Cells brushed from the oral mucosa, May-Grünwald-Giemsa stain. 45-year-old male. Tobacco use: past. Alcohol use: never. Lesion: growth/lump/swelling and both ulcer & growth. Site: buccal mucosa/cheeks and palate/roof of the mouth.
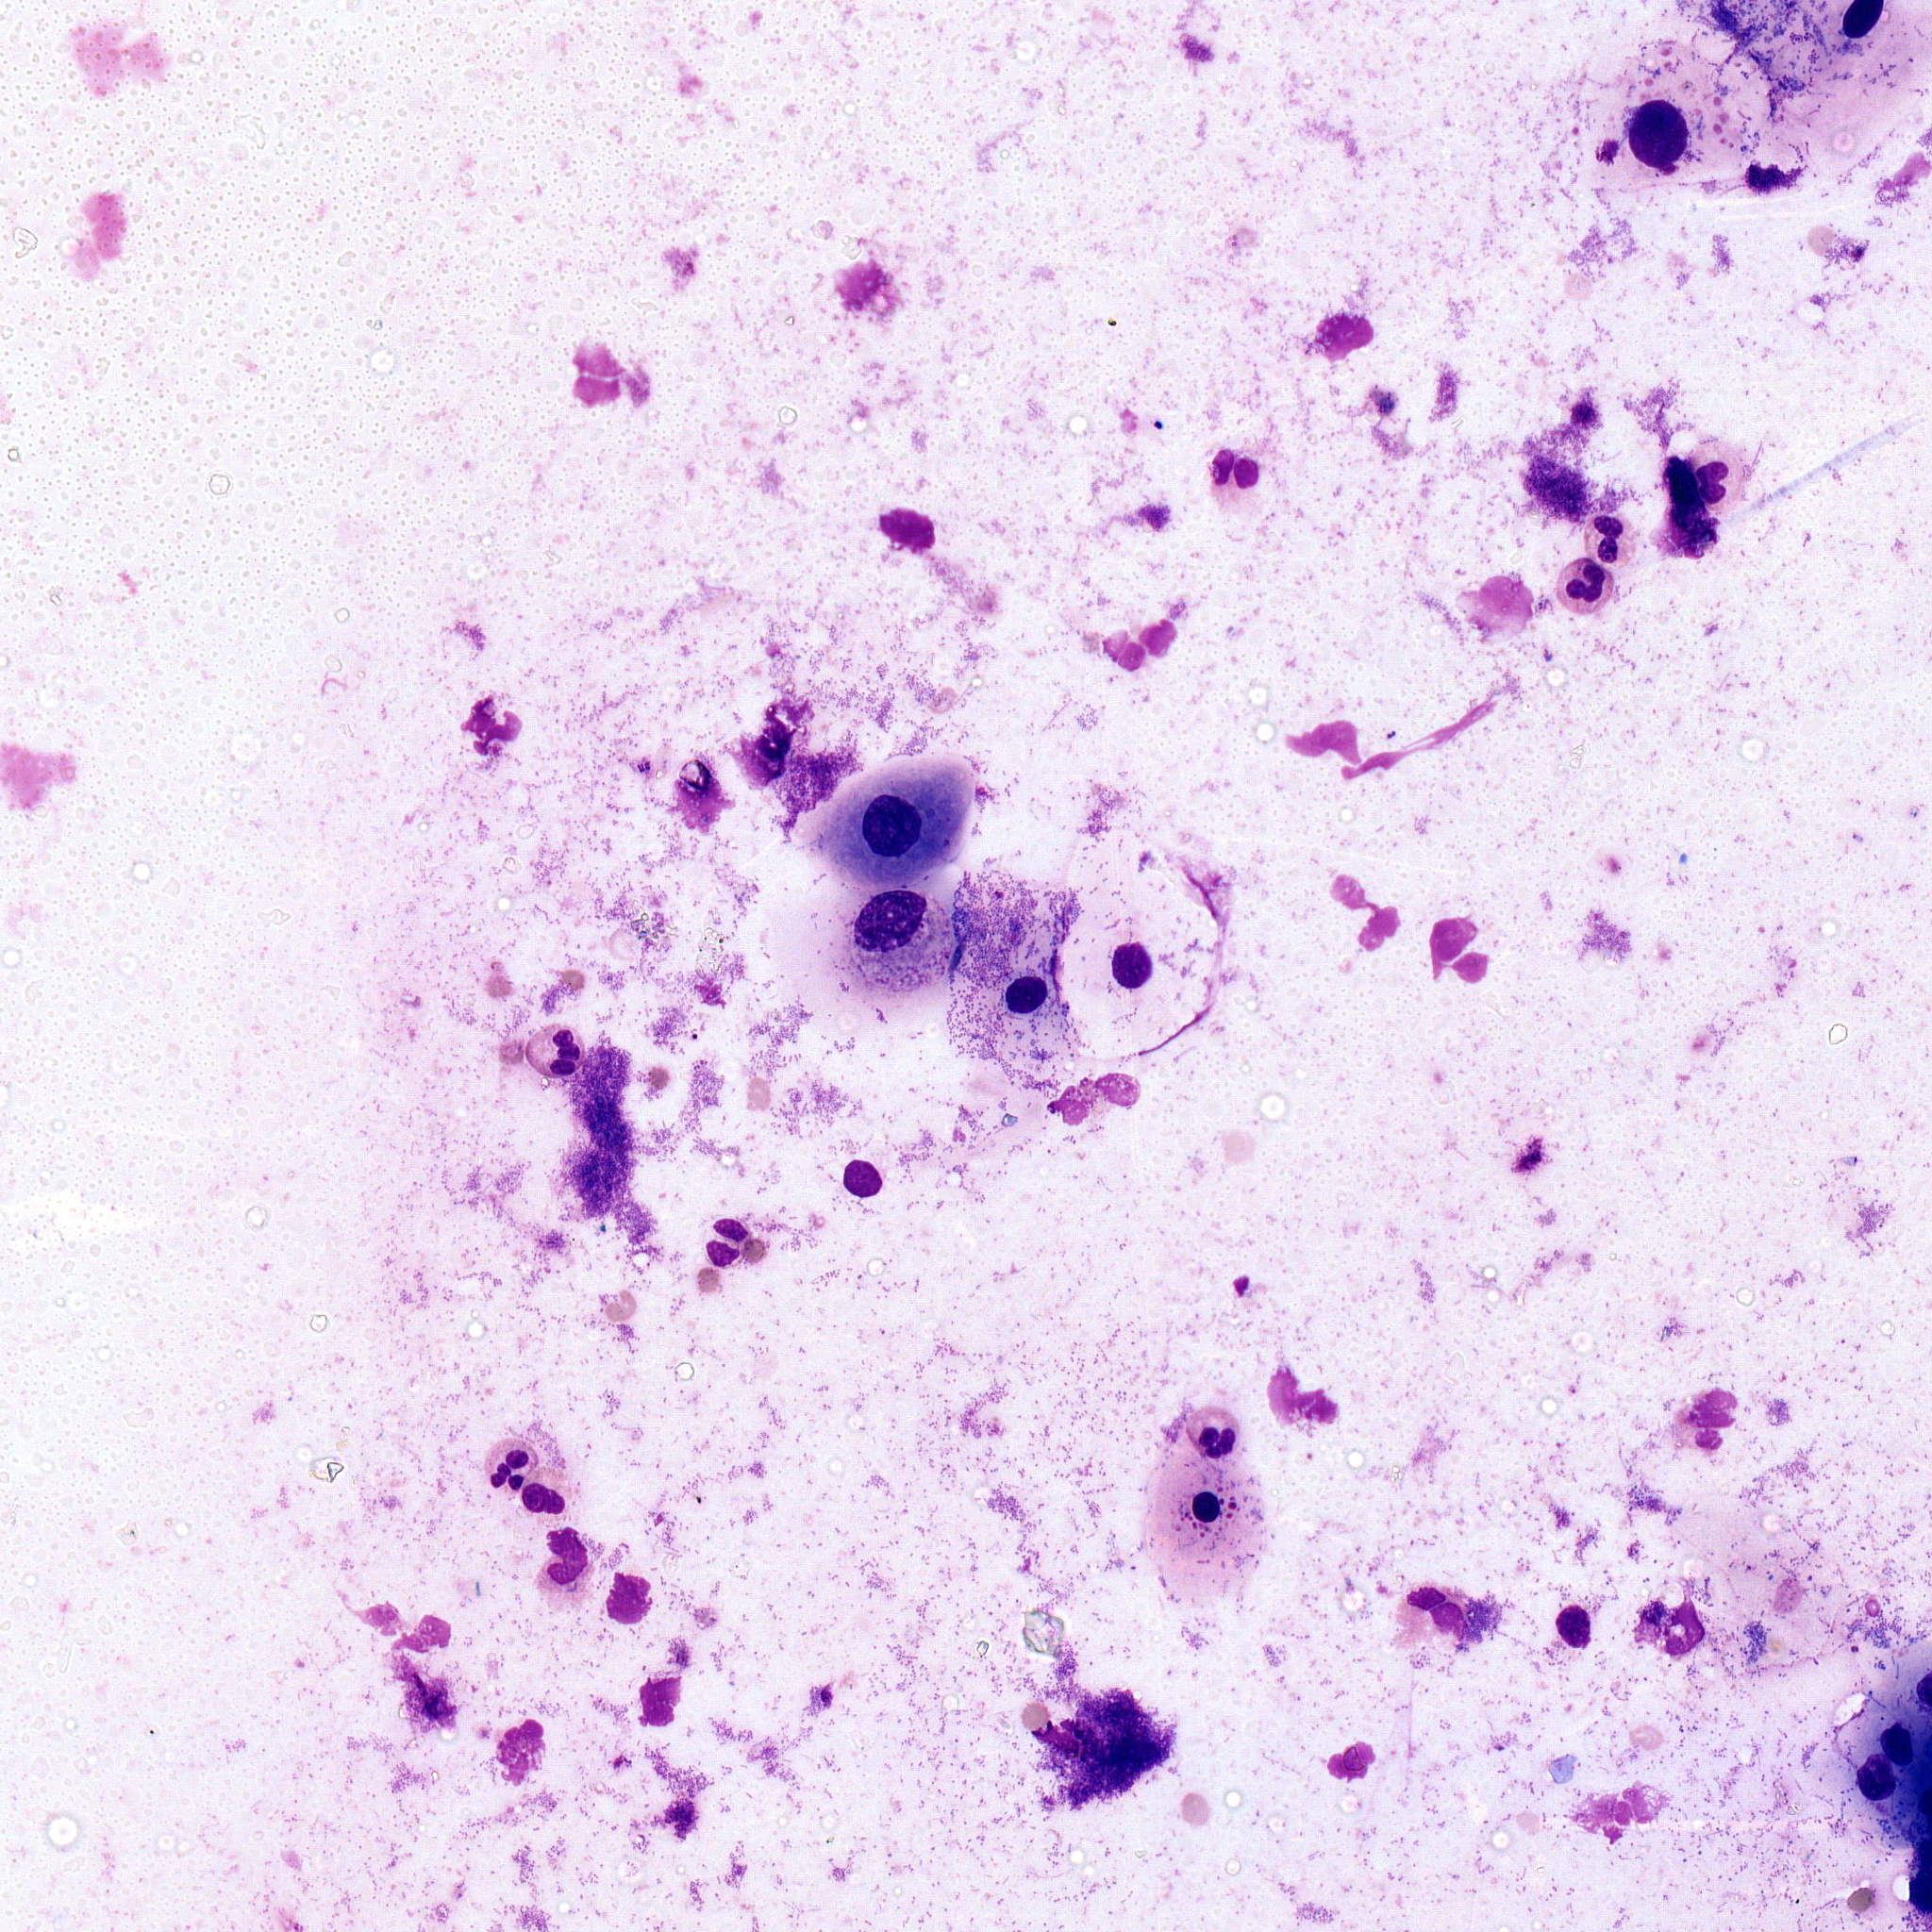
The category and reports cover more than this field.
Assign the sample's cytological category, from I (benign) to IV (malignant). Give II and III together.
Category II or III: mild changes up to atypical or suspicious cells, not definitely malignant.
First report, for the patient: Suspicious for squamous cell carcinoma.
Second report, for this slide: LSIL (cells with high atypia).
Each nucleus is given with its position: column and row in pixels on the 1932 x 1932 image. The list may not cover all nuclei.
Nuclei: column 1864, row 18; column 1657, row 137; column 891, row 825; column 890, row 921; column 1132, row 965; column 1026, row 995; column 1206, row 1507; column 1924, row 1690; column 1896, row 1744; column 1875, row 1776